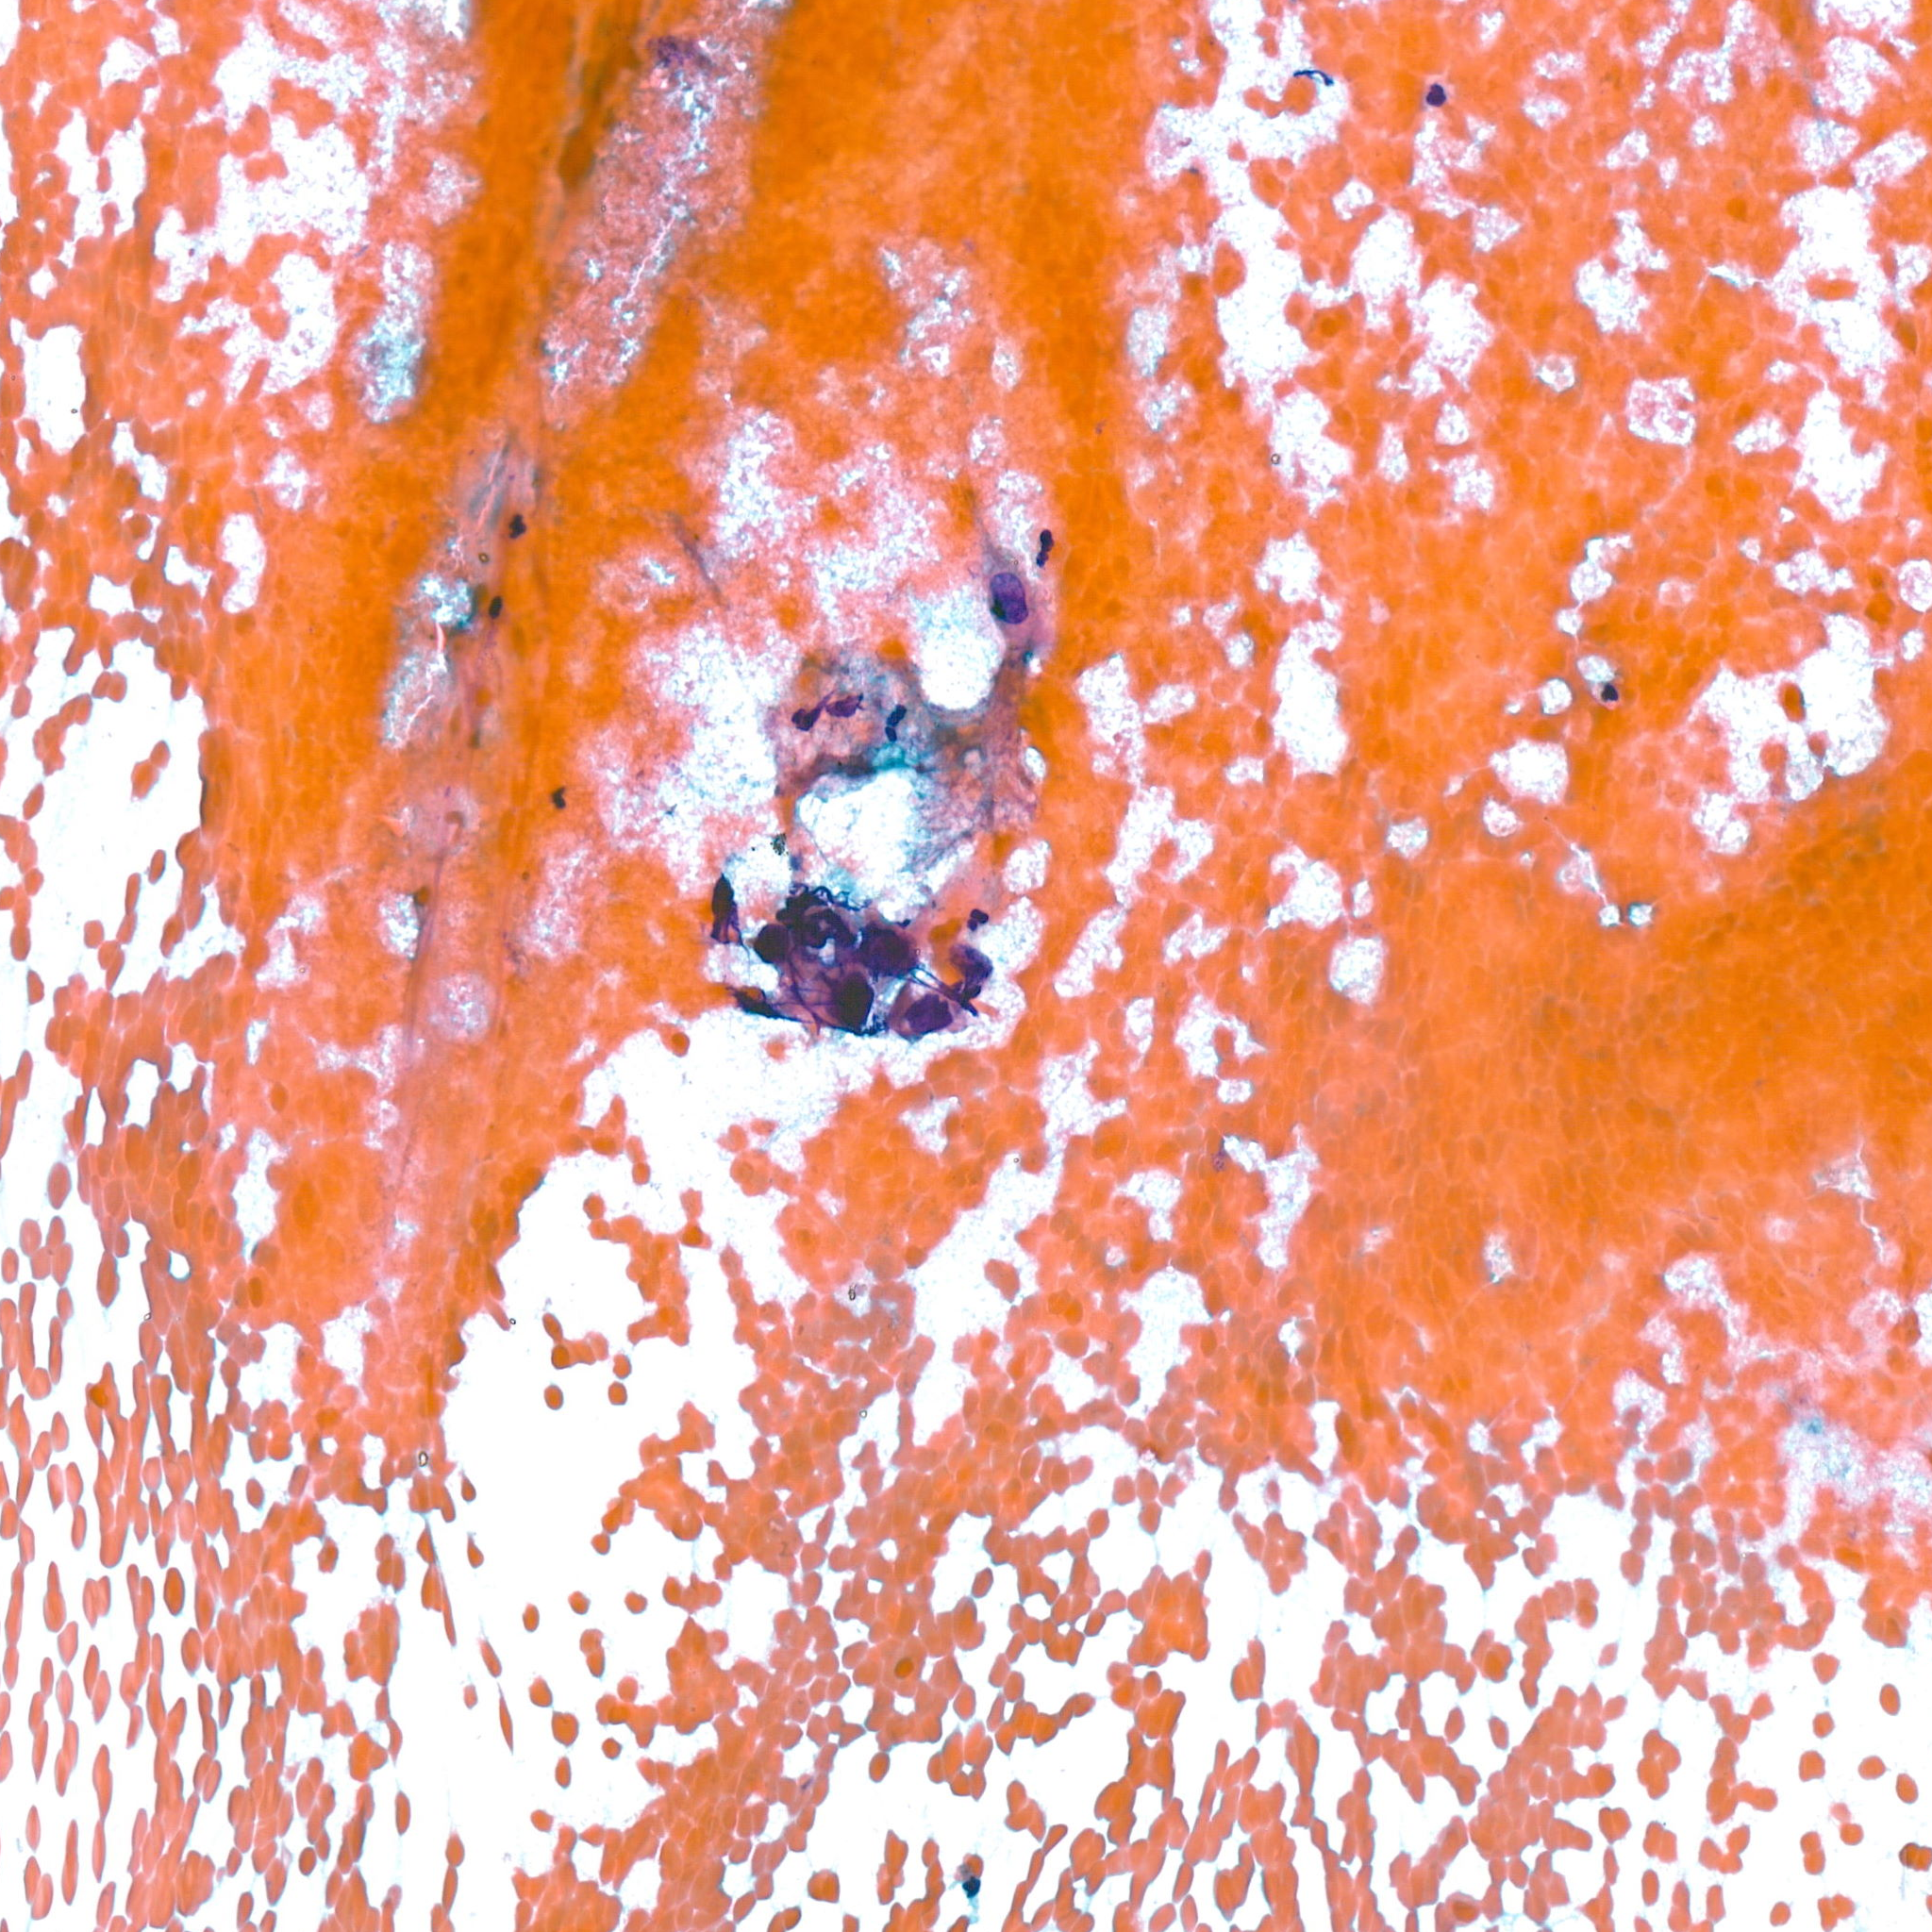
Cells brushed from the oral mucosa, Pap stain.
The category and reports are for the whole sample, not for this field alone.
Sample category II or III (scale I to IV): changes from mild to suspicious, short of a definite malignant diagnosis.
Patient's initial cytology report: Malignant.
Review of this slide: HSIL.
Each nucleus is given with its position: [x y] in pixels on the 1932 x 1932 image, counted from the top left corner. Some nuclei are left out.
Nuclei: [1009 597]; [772 943]; [884 951]; [853 1001]; [929 1014]